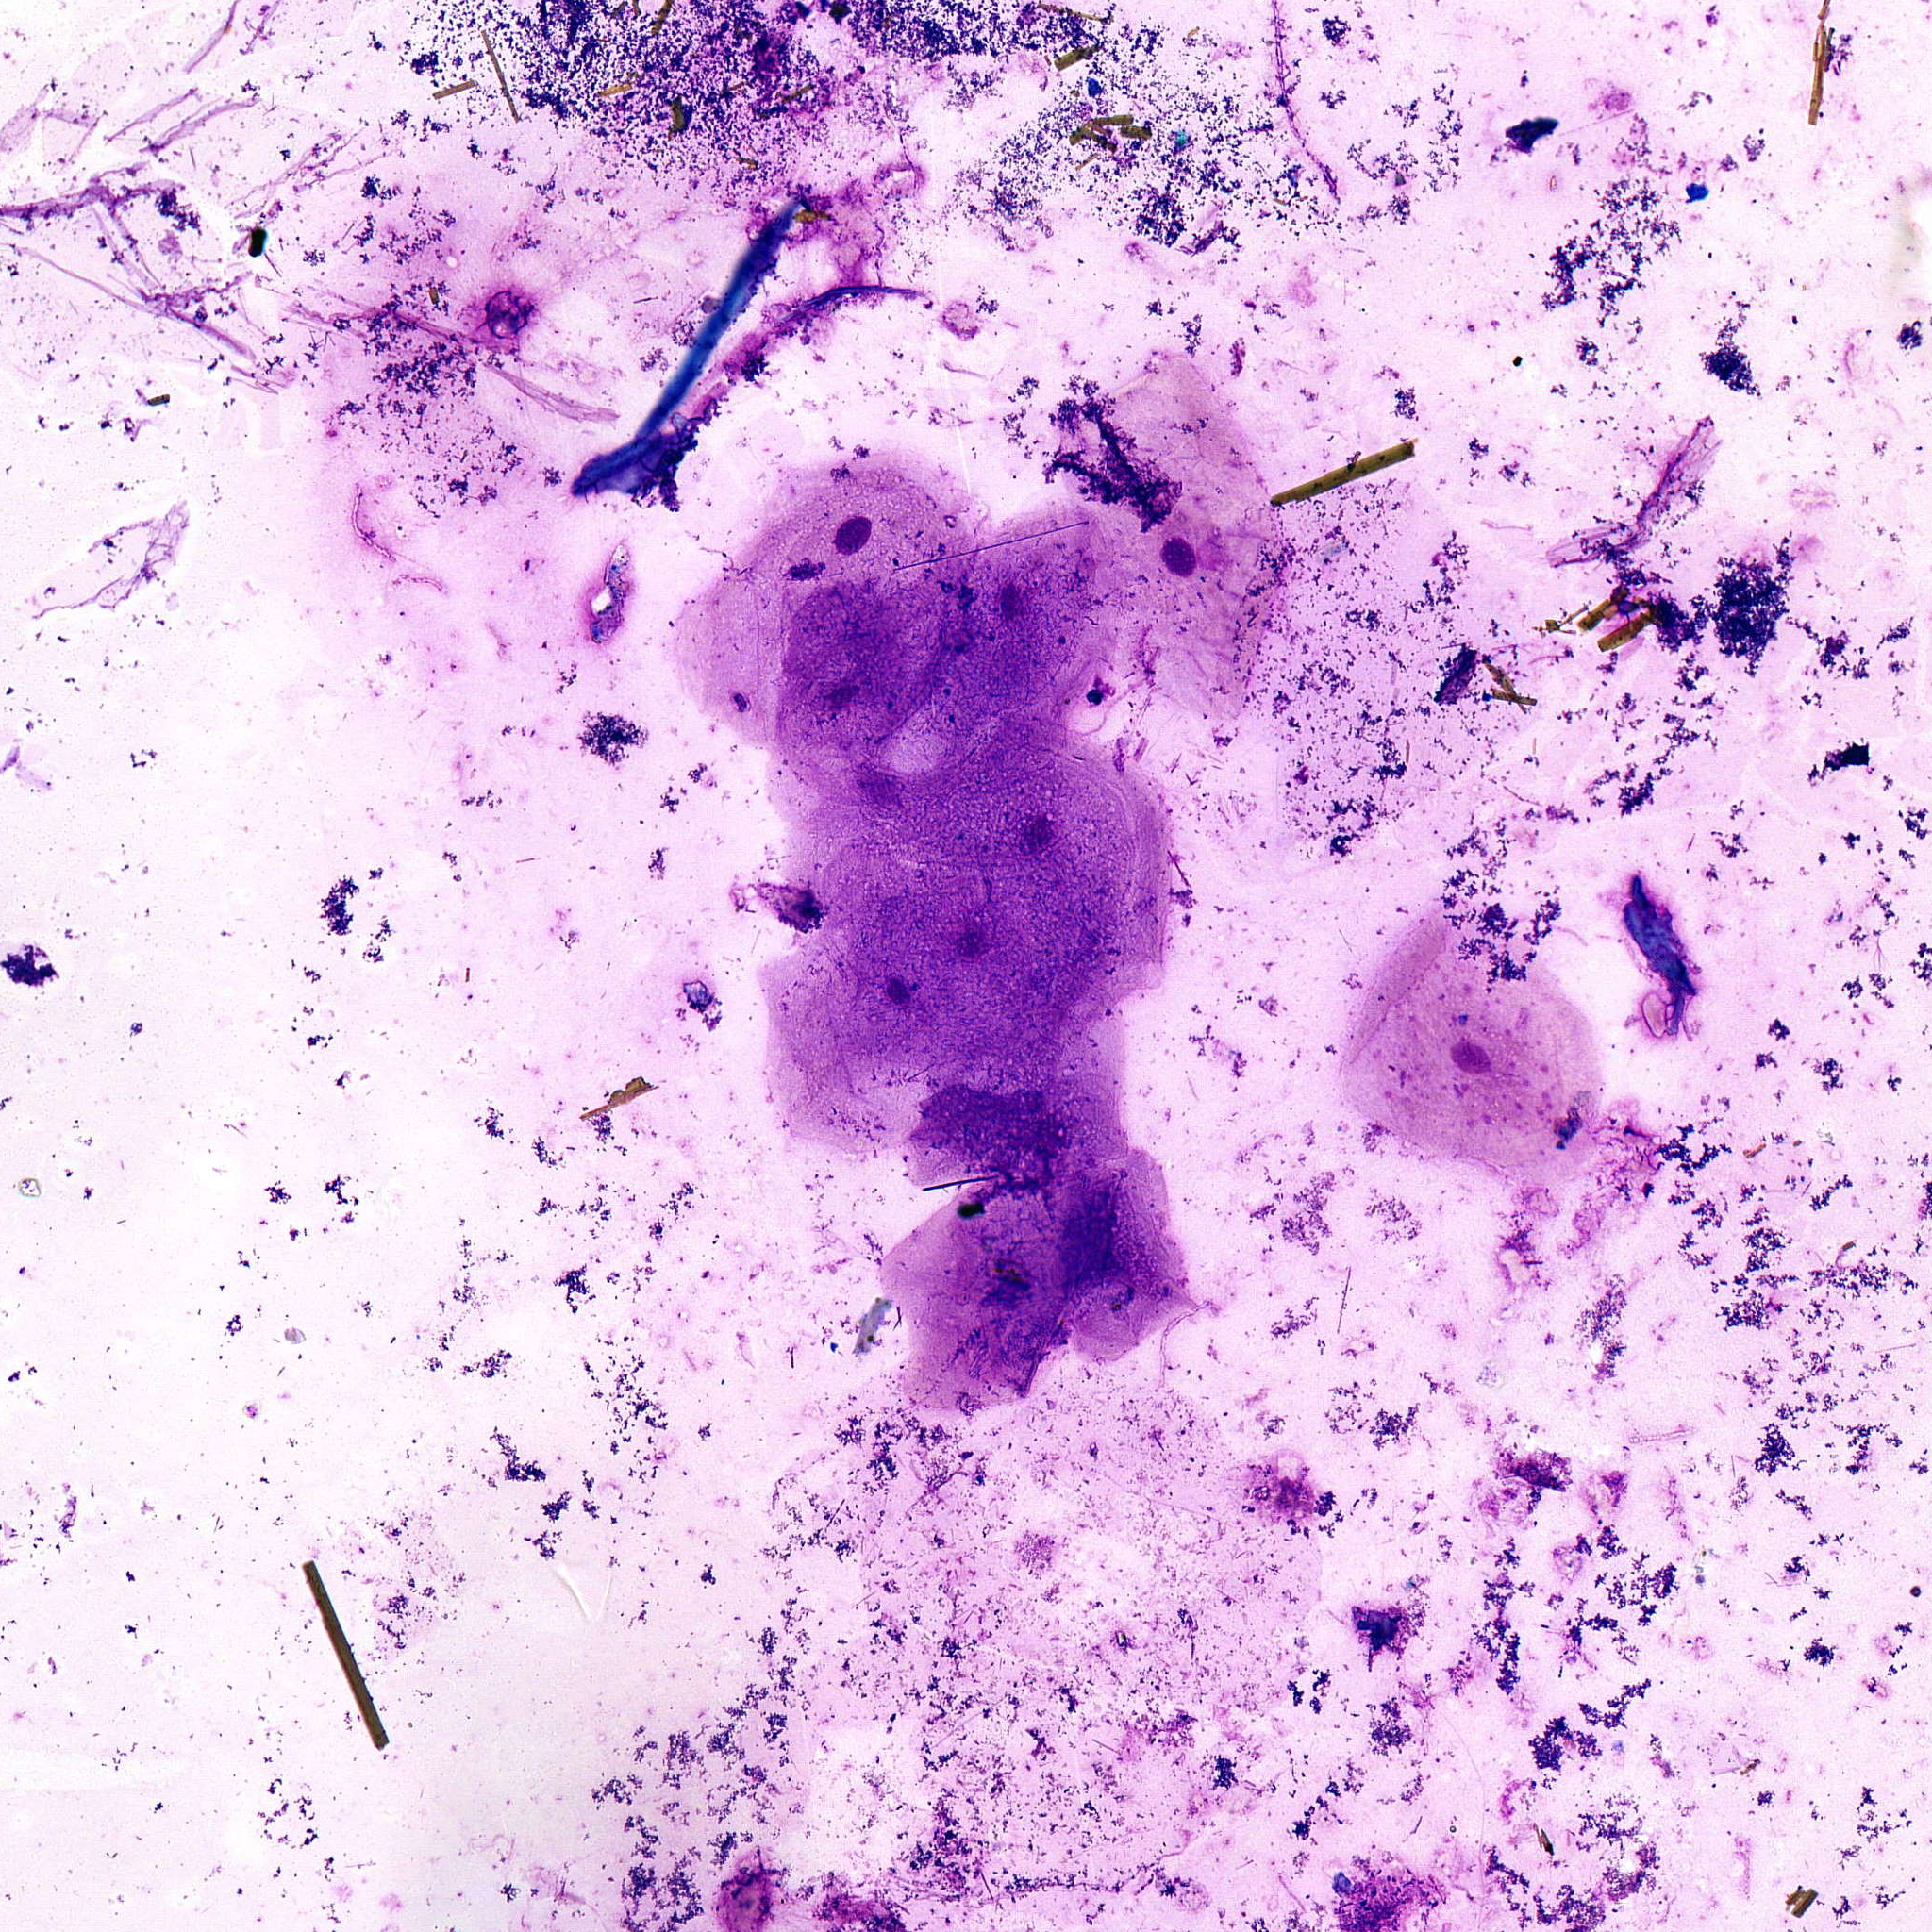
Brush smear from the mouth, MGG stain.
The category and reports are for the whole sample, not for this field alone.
Cytological category of the sample: I of IV, benign squamous cells without atypia.
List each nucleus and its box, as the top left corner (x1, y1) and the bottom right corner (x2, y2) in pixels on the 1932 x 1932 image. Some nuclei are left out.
Nuclei: x1=833, y1=515, x2=871, y2=554; x1=1161, y1=537, x2=1196, y2=576; x1=1001, y1=581, x2=1023, y2=617; x1=827, y1=685, x2=858, y2=712; x1=1019, y1=818, x2=1051, y2=854; x1=887, y1=978, x2=910, y2=1004; x1=1452, y1=1041, x2=1490, y2=1072
Original report on the patient: Normal.
Later read of this slide: NILM.